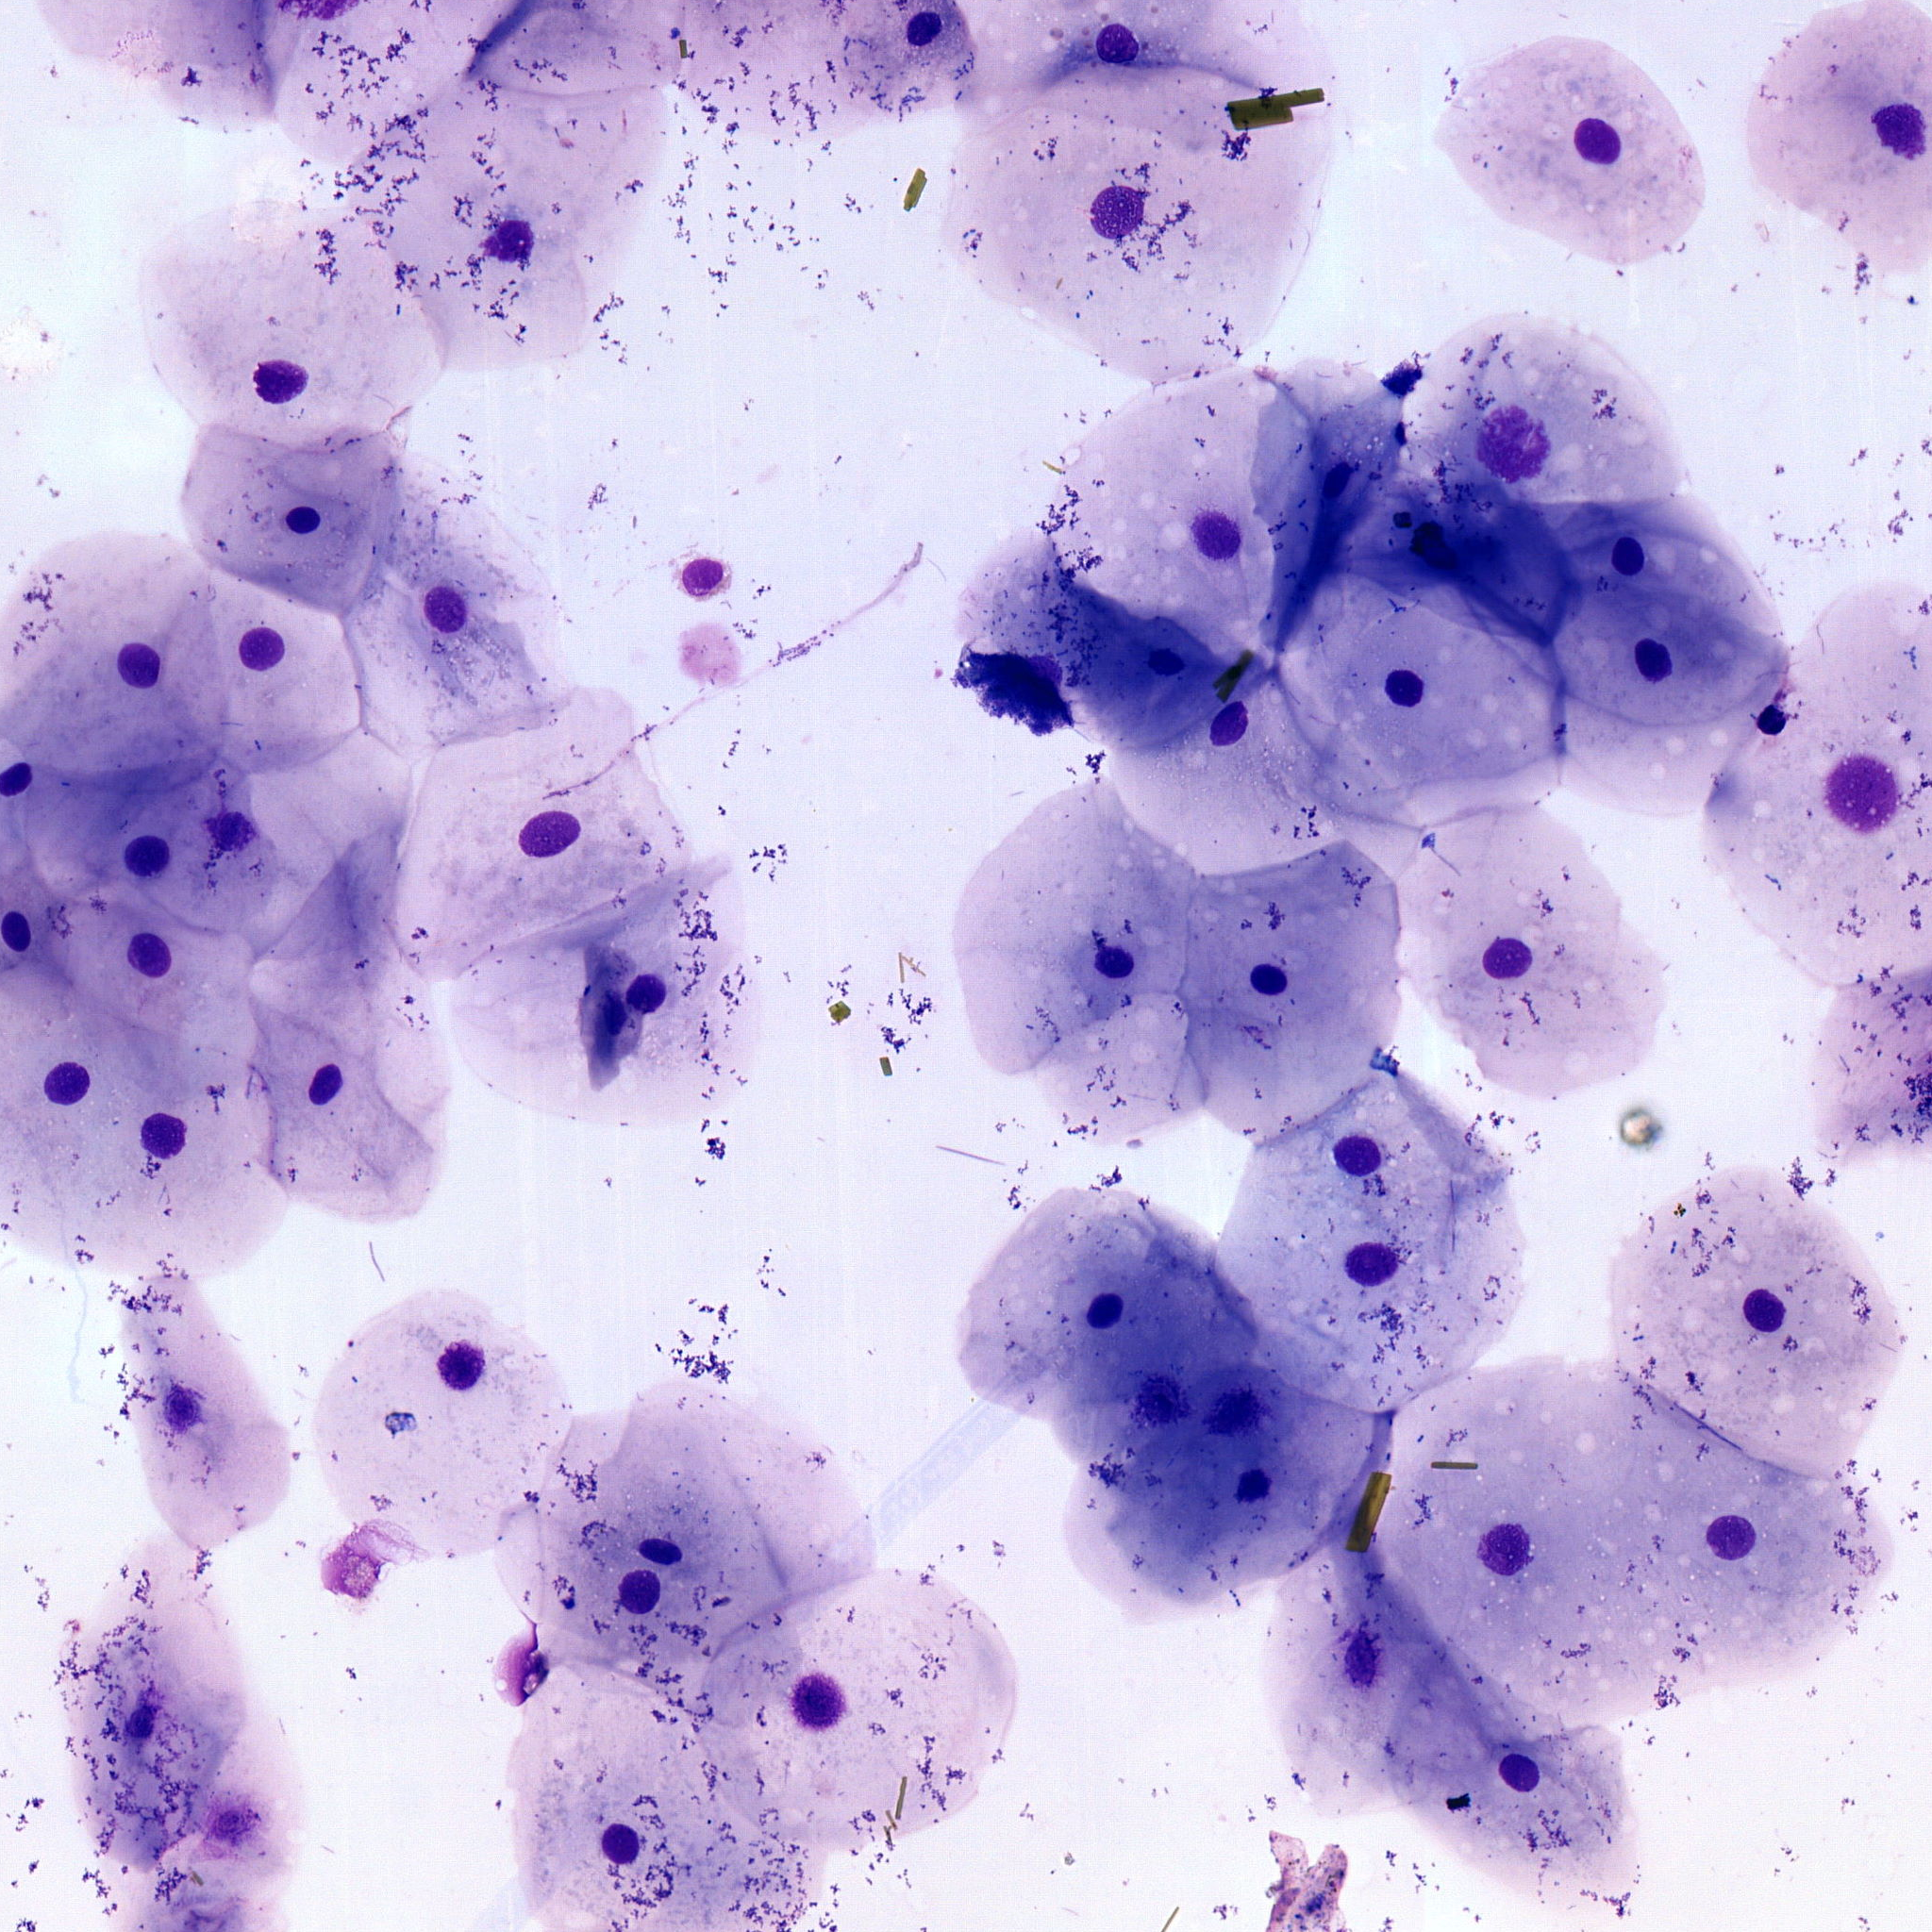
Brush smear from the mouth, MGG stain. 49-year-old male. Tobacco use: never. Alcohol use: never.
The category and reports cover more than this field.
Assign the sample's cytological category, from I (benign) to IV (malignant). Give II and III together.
Category I: benign squamous cells without atypia.
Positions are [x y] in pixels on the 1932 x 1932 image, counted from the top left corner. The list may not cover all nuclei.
Nuclei: [924 28]; [1117 43]; [1899 131]; [1598 141]; [1118 212]; [509 241]; [280 382]; [303 520]; [1216 535]; [1628 555]; [445 609]; [261 648]; [1653 660]; [139 665]; [1404 689]; [1229 724]; [16 779]; [1861 793]; [550 833]; [147 856]; [16 932]; [149 955]; [1507 958]; [1114 958]; [1268 979]; [646 994]; [67 1083]; [325 1084]; [163 1136]; [1357 1155]; [1373 1264]; [1104 1311]; [1764 1311]; [460 1365]; [1160 1400]; [182 1409]; [1236 1413]; [1253 1485]; [1730 1538]; [1504 1549]; [660 1551]; [639 1591]; [1360 1659]; [818 1701]; [142 1723]; [1519 1772]; [621 1844]
First report, for the patient: Normal.
Second report, for this slide: NILM.